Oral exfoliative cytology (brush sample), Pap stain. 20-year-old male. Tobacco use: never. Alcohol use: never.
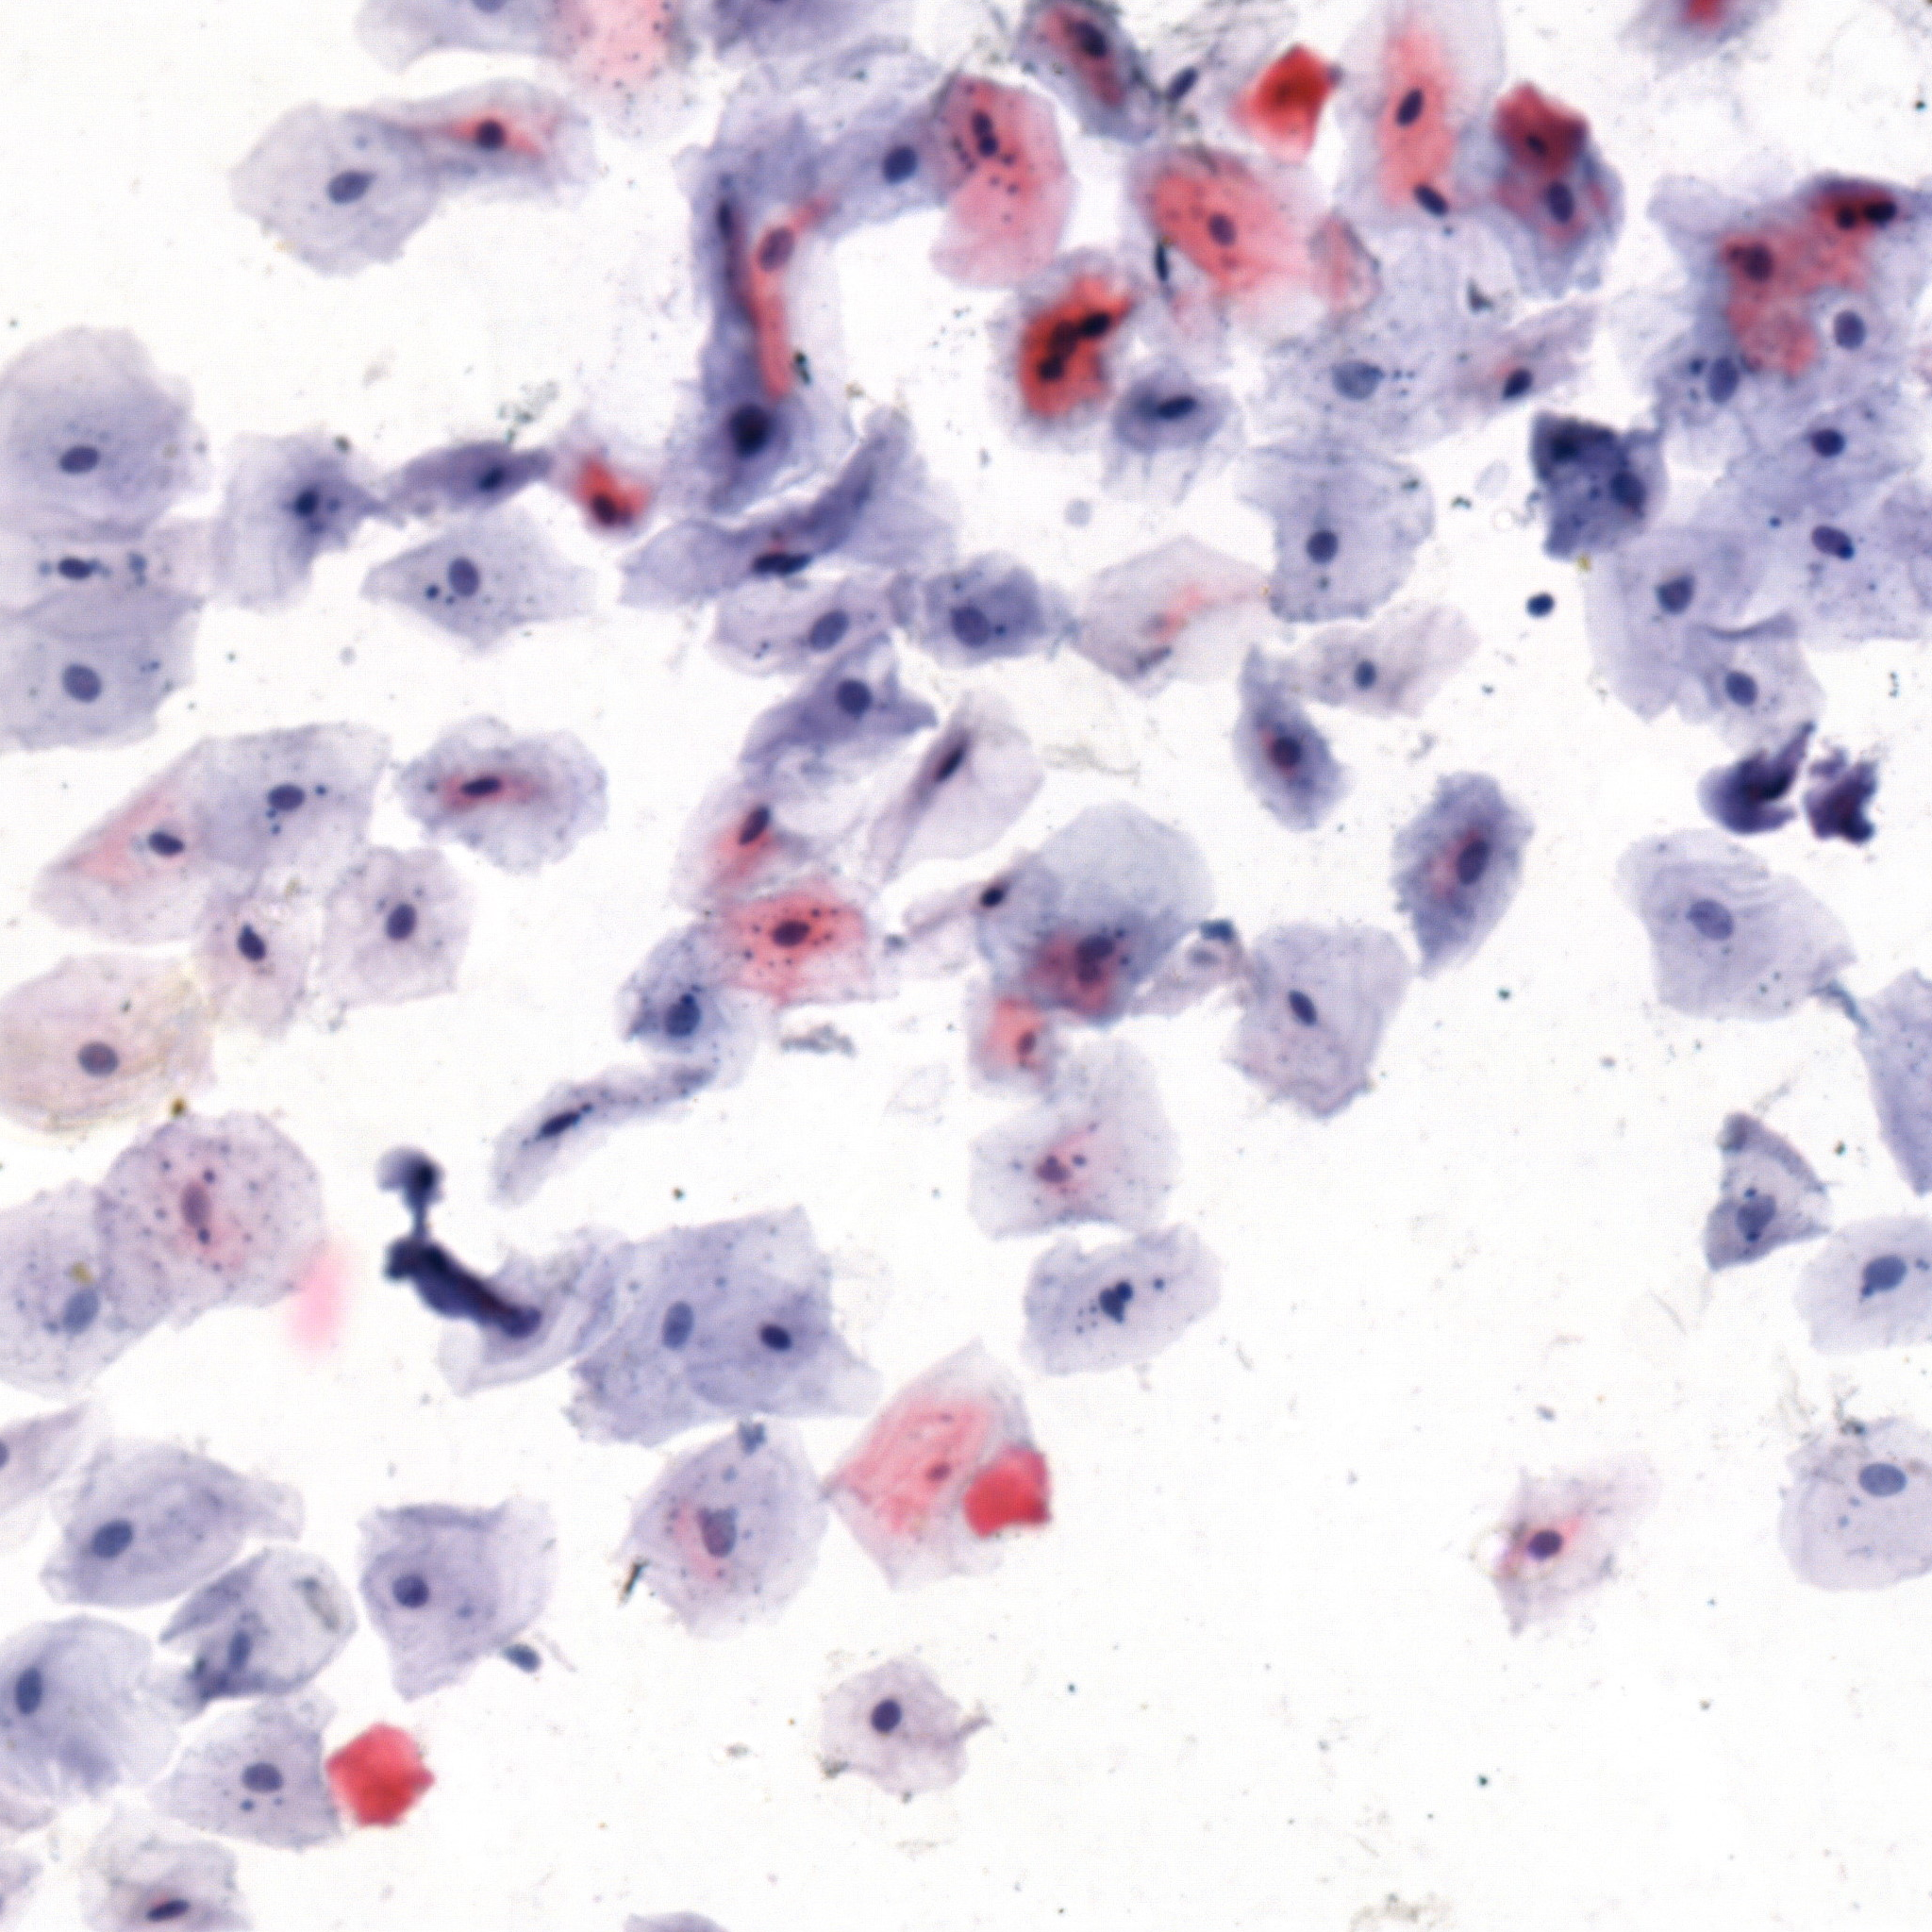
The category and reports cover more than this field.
Cytological category of the sample: I of IV, benign squamous cells without atypia.
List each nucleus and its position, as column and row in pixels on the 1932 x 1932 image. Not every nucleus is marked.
Nuclei: column 1091, row 39; column 1409, row 107; column 984, row 133; column 490, row 134; column 899, row 165; column 350, row 187; column 1432, row 200; column 1559, row 202; column 1222, row 230; column 774, row 249; column 1748, row 260; column 1850, row 329; column 1358, row 379; column 1723, row 380; column 1517, row 383; column 1176, row 407; column 751, row 431; column 1825, row 443; column 79, row 459; column 1628, row 495; column 306, row 503; column 609, row 507; column 1832, row 542; column 1322, row 546; column 781, row 564; column 77, row 568; column 463, row 577; column 1674, row 594; column 974, row 625; column 828, row 629; column 1365, row 674; column 81, row 683; column 1741, row 689; column 854, row 699; column 1285, row 754; column 481, row 789; column 286, row 800; column 753, row 826; column 166, row 842; column 1473, row 859; column 992, row 898; column 1709, row 919; column 401, row 921; column 791, row 933; column 251, row 942; column 1096, row 960; column 1302, row 1007; column 683, row 1014; column 98, row 1059; column 196, row 1205; column 1756, row 1217; column 1886, row 1274; column 1111, row 1307; column 79, row 1313; column 678, row 1325; column 776, row 1337; column 1882, row 1479; column 716, row 1532; column 111, row 1539; column 1545, row 1545; column 410, row 1591; column 240, row 1651; column 28, row 1690; column 886, row 1716; column 262, row 1777
Original report on the patient: Superficial squamous epithelial cells in an amorphous background.
Later read of this slide: Superficial cells in amorphous background, NILM.